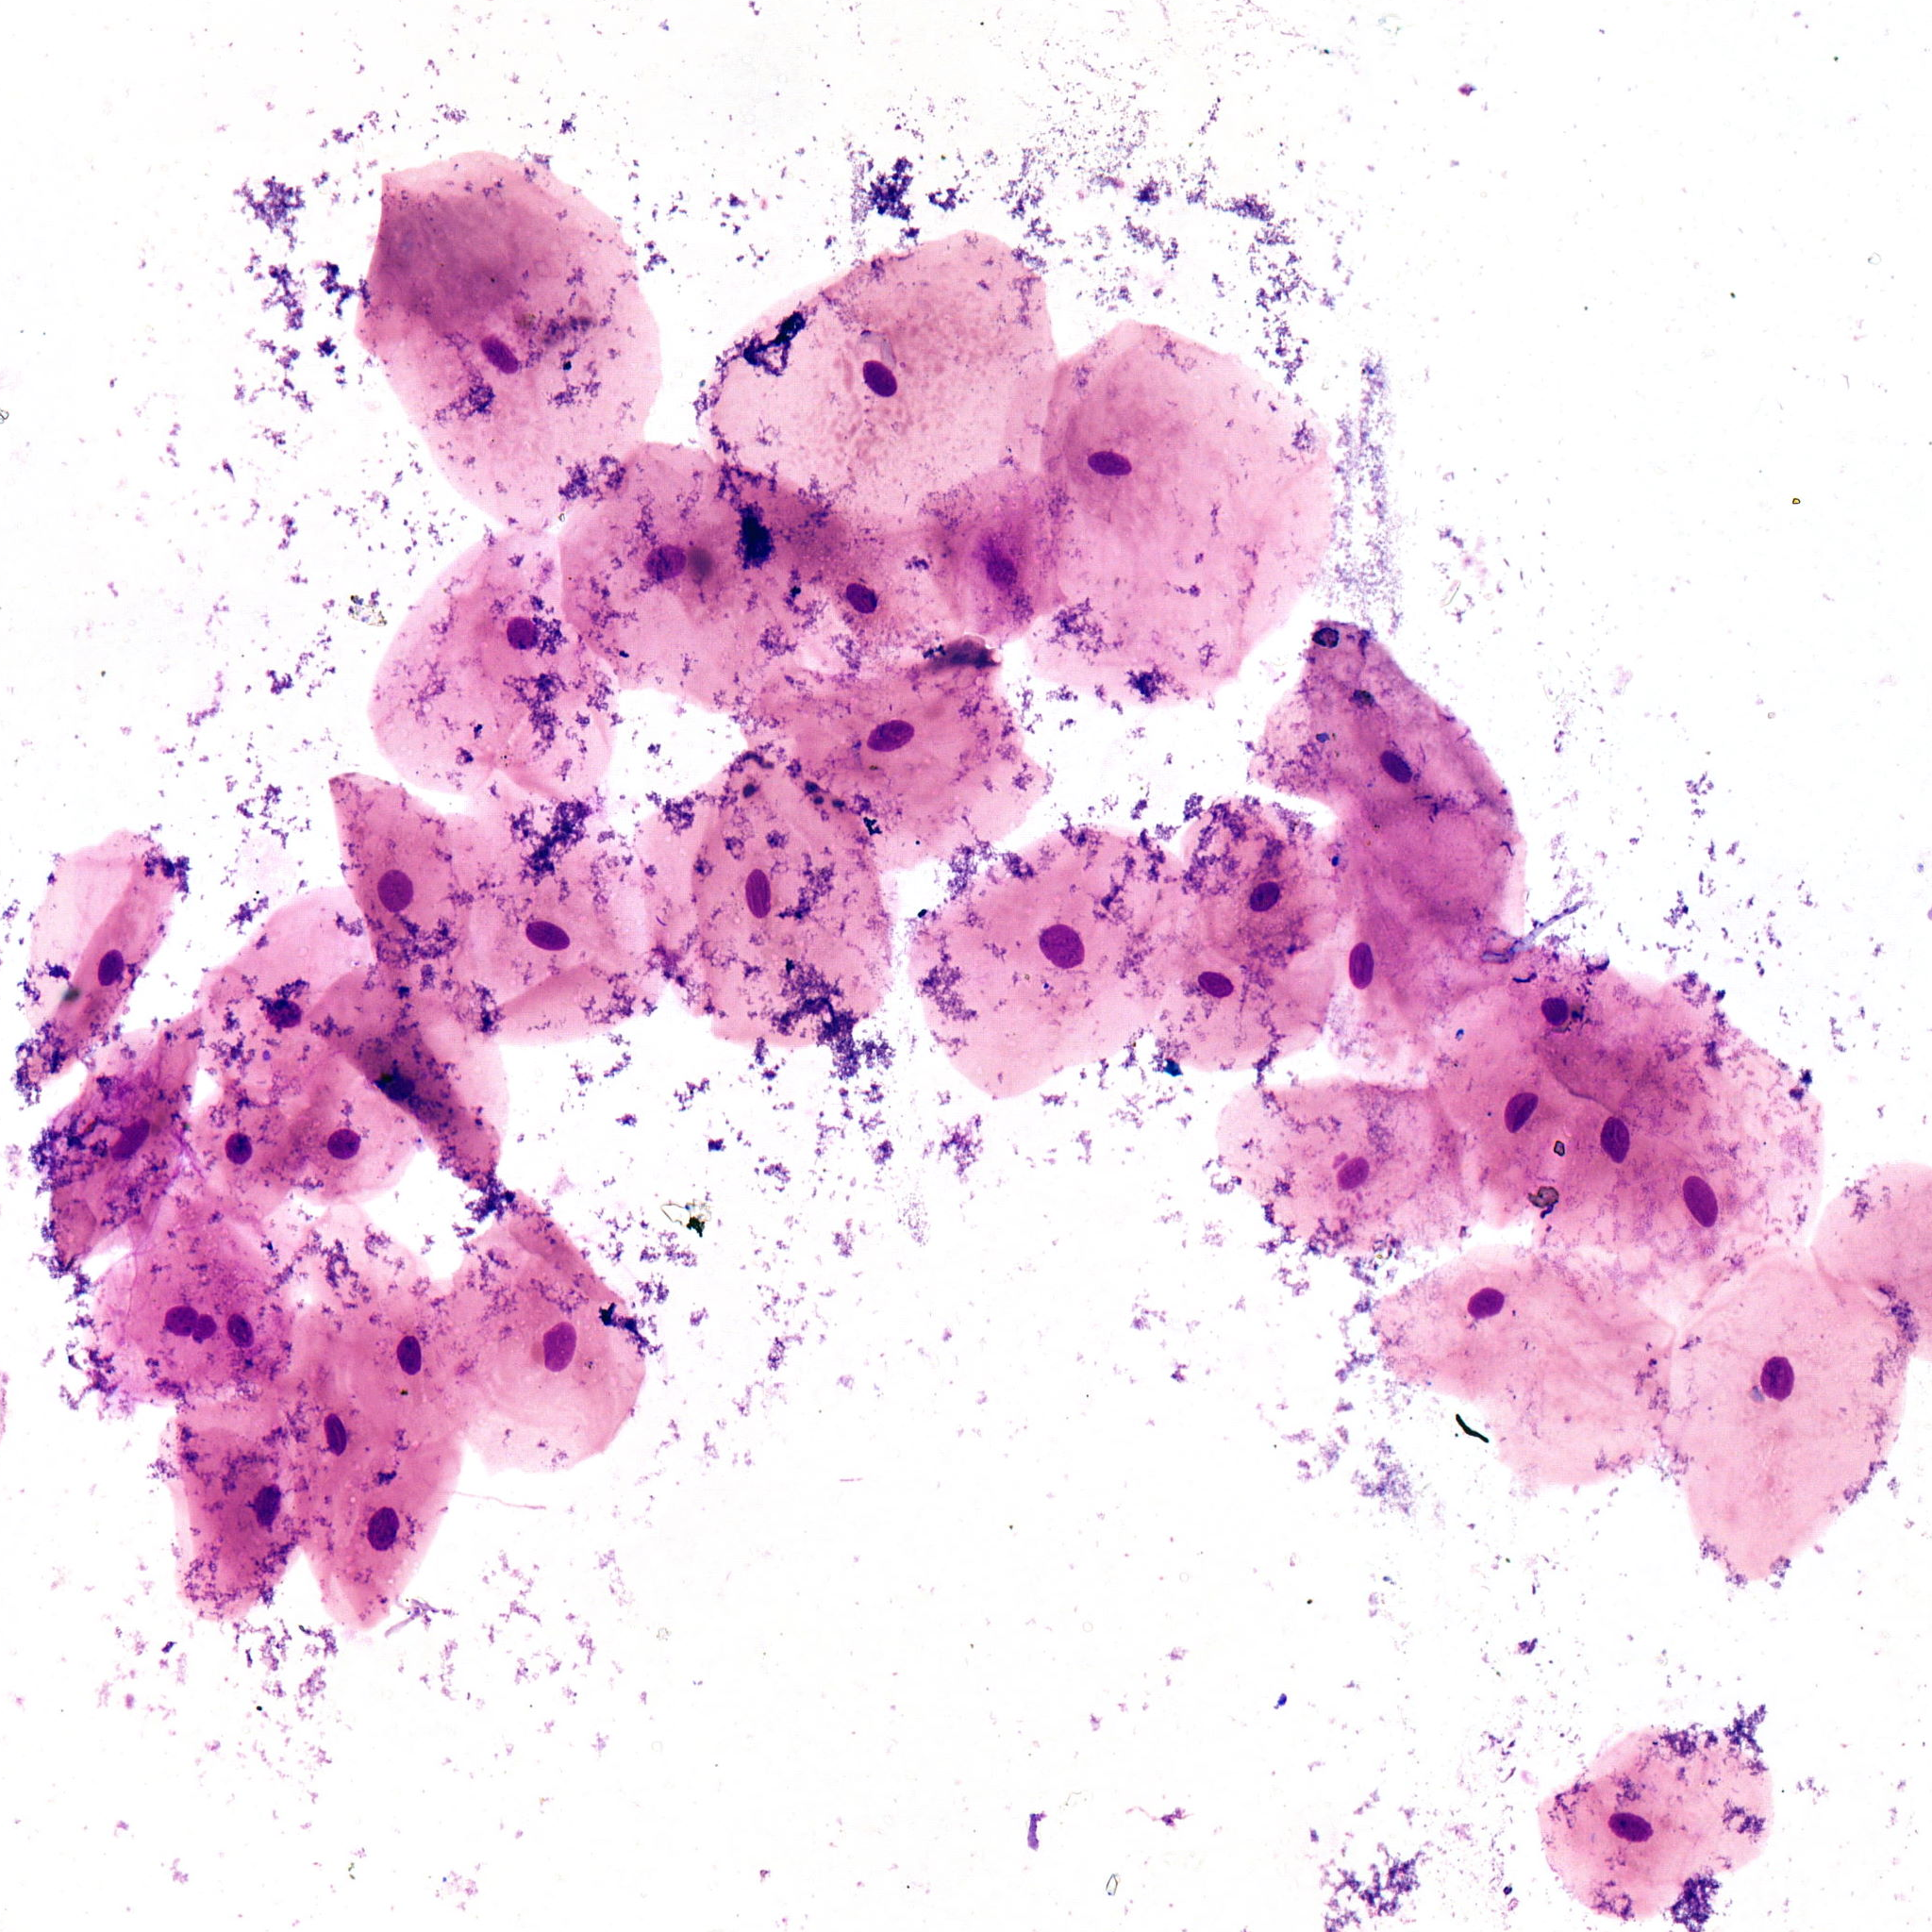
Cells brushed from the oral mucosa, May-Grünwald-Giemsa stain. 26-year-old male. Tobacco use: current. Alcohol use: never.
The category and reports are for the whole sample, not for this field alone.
The sample was graded category I on a scale from I to IV: benign squamous cells without atypia.
Patient's initial cytology report: Normal.
Review of this slide: NILM.
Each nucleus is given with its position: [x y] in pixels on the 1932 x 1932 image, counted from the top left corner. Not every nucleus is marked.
Nuclei: [500 354]; [880 378]; [1109 463]; [666 563]; [1001 569]; [861 598]; [522 633]; [890 735]; [1396 766]; [395 891]; [758 893]; [1265 896]; [548 935]; [1061 946]; [1361 965]; [112 967]; [1215 984]; [1555 1011]; [284 1014]; [396 1088]; [1521 1112]; [1615 1139]; [130 1140]; [343 1143]; [238 1148]; [1352 1173]; [1700 1201]; [1486 1304]; [181 1322]; [239 1330]; [559 1346]; [409 1355]; [1776 1378]; [336 1434]; [265 1506]; [383 1529]; [1631 1828]